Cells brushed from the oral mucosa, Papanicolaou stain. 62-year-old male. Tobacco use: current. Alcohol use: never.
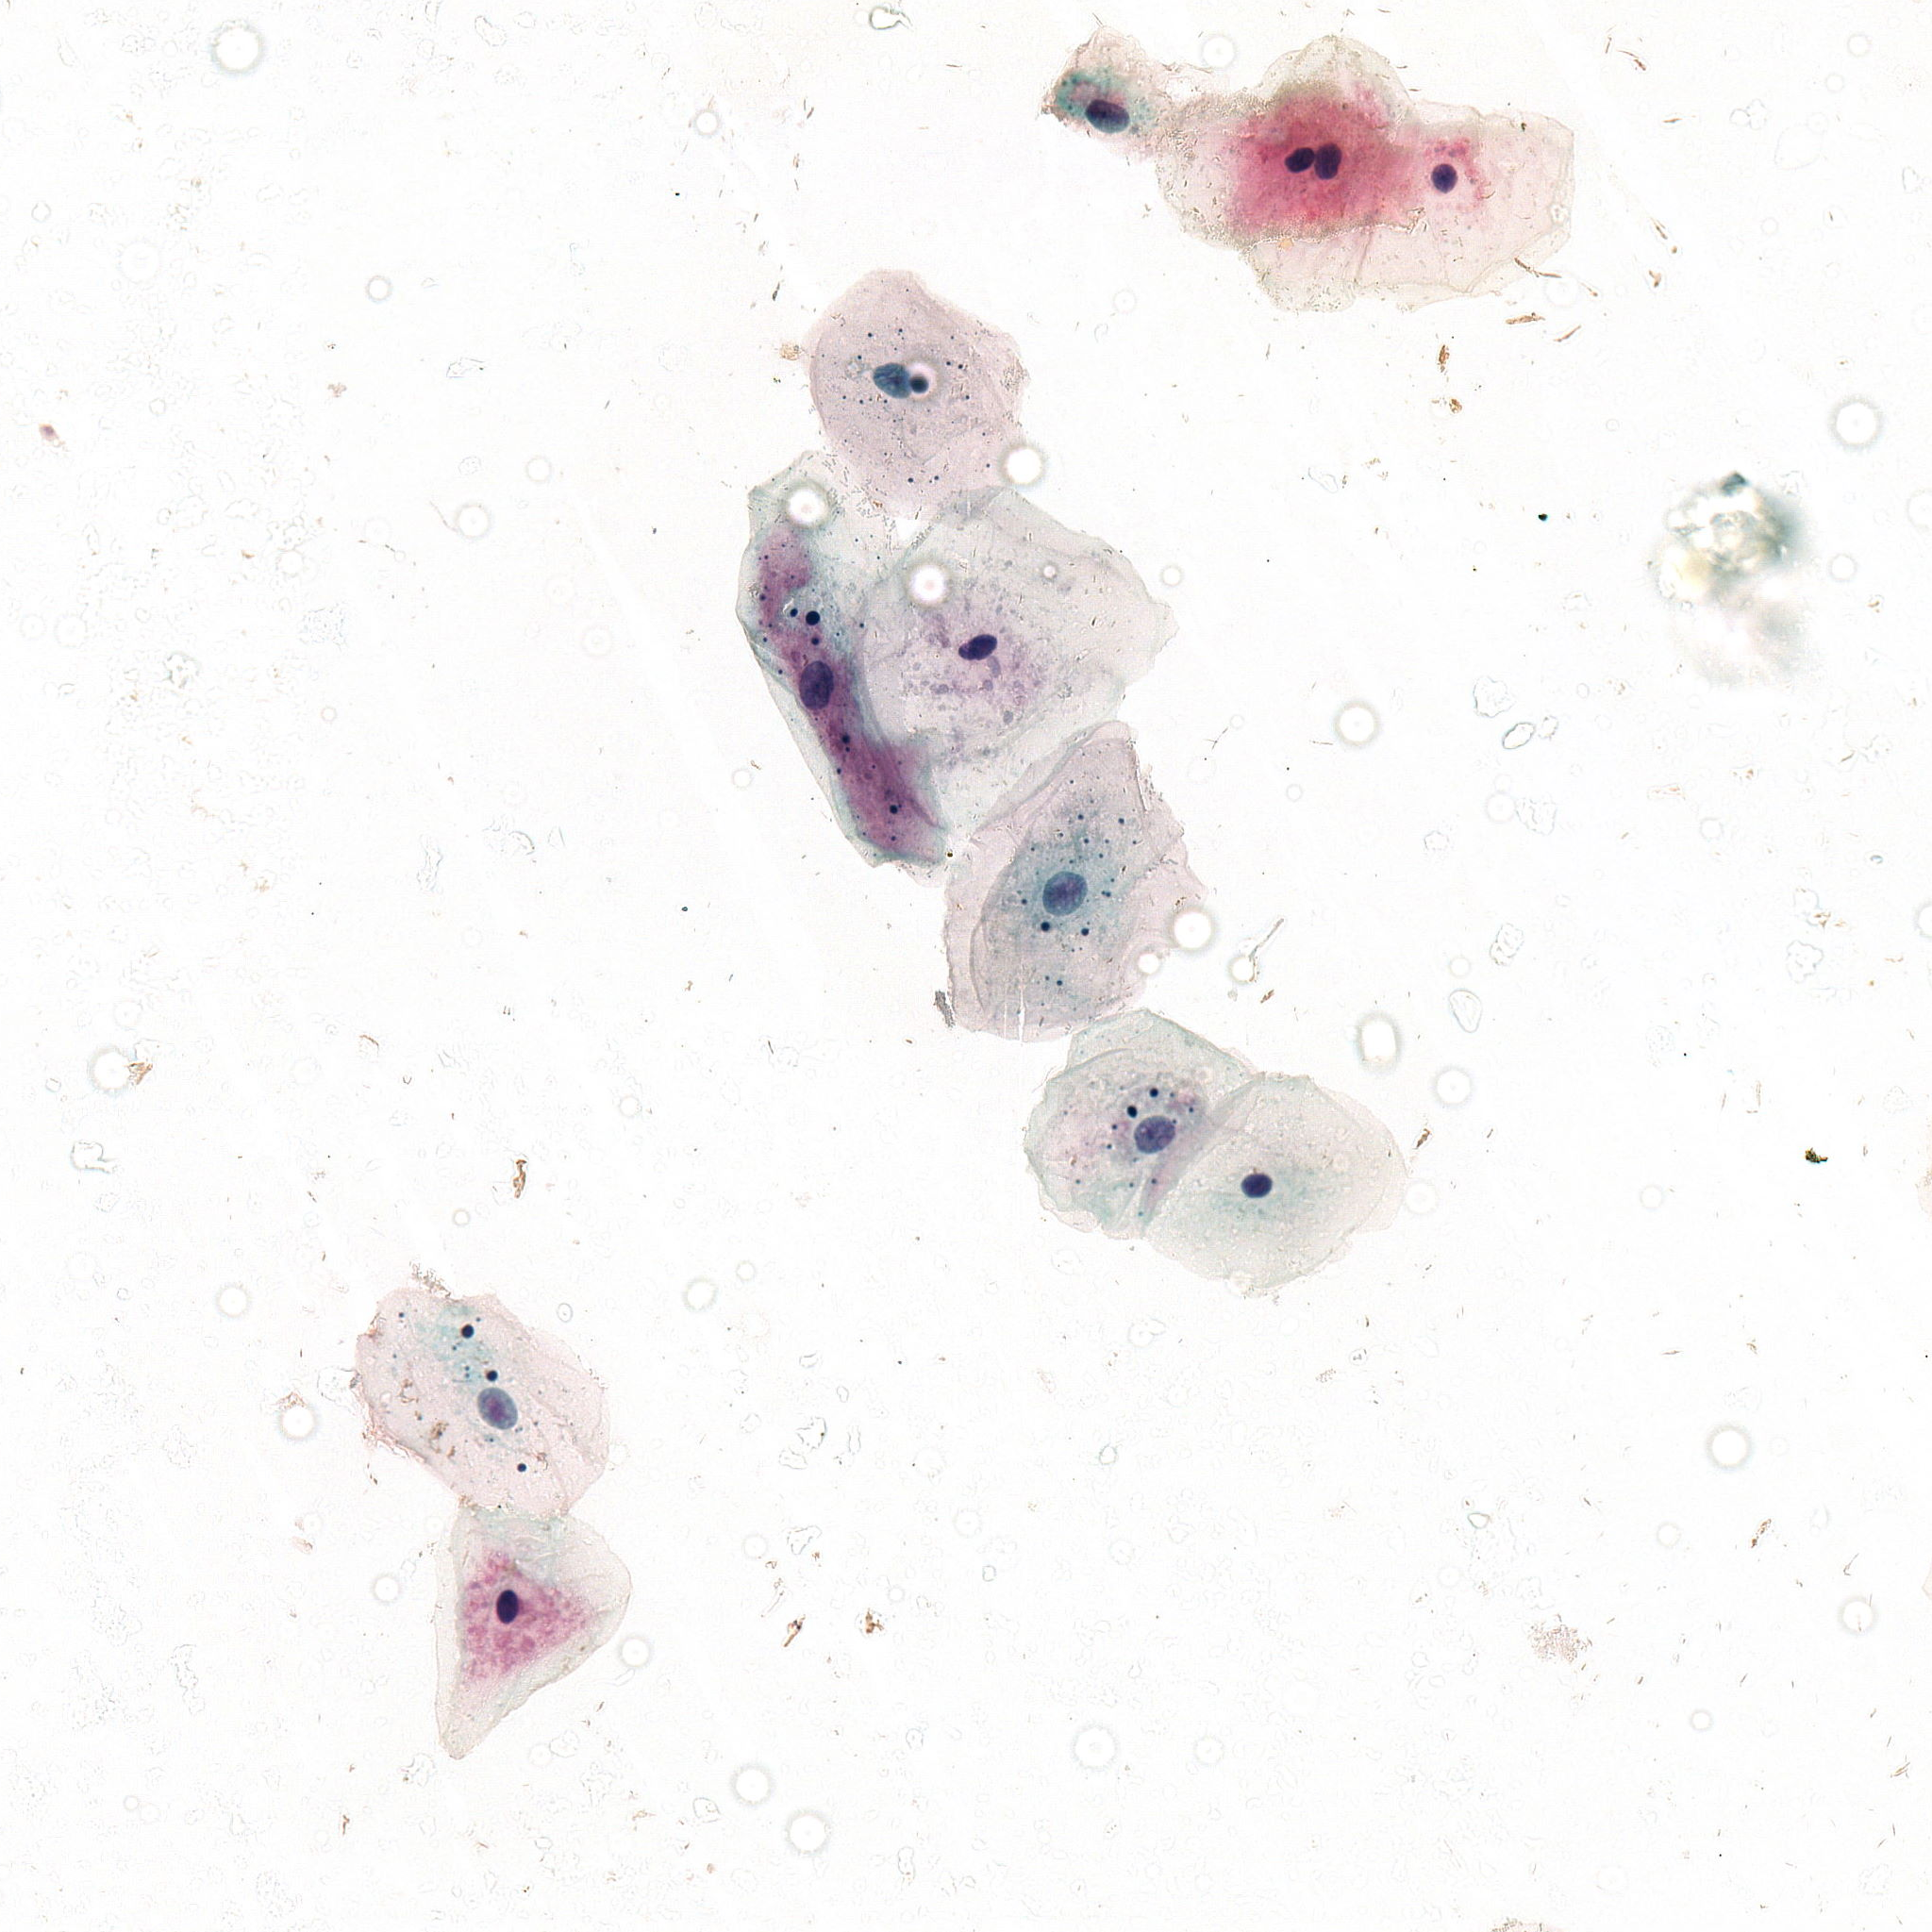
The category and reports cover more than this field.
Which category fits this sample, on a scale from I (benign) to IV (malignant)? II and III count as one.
Category I: normal or benign squamous epithelial cells, no cytological atypia.
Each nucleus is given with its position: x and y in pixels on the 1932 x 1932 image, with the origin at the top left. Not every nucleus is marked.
Nuclei: x=1108, y=116; x=1299, y=159; x=1329, y=161; x=1444, y=178; x=889, y=380; x=978, y=646; x=815, y=686; x=1066, y=893; x=1155, y=1134; x=1257, y=1185; x=498, y=1407; x=506, y=1606
Original report on the patient: Normal.
Later read of this slide: NILM.